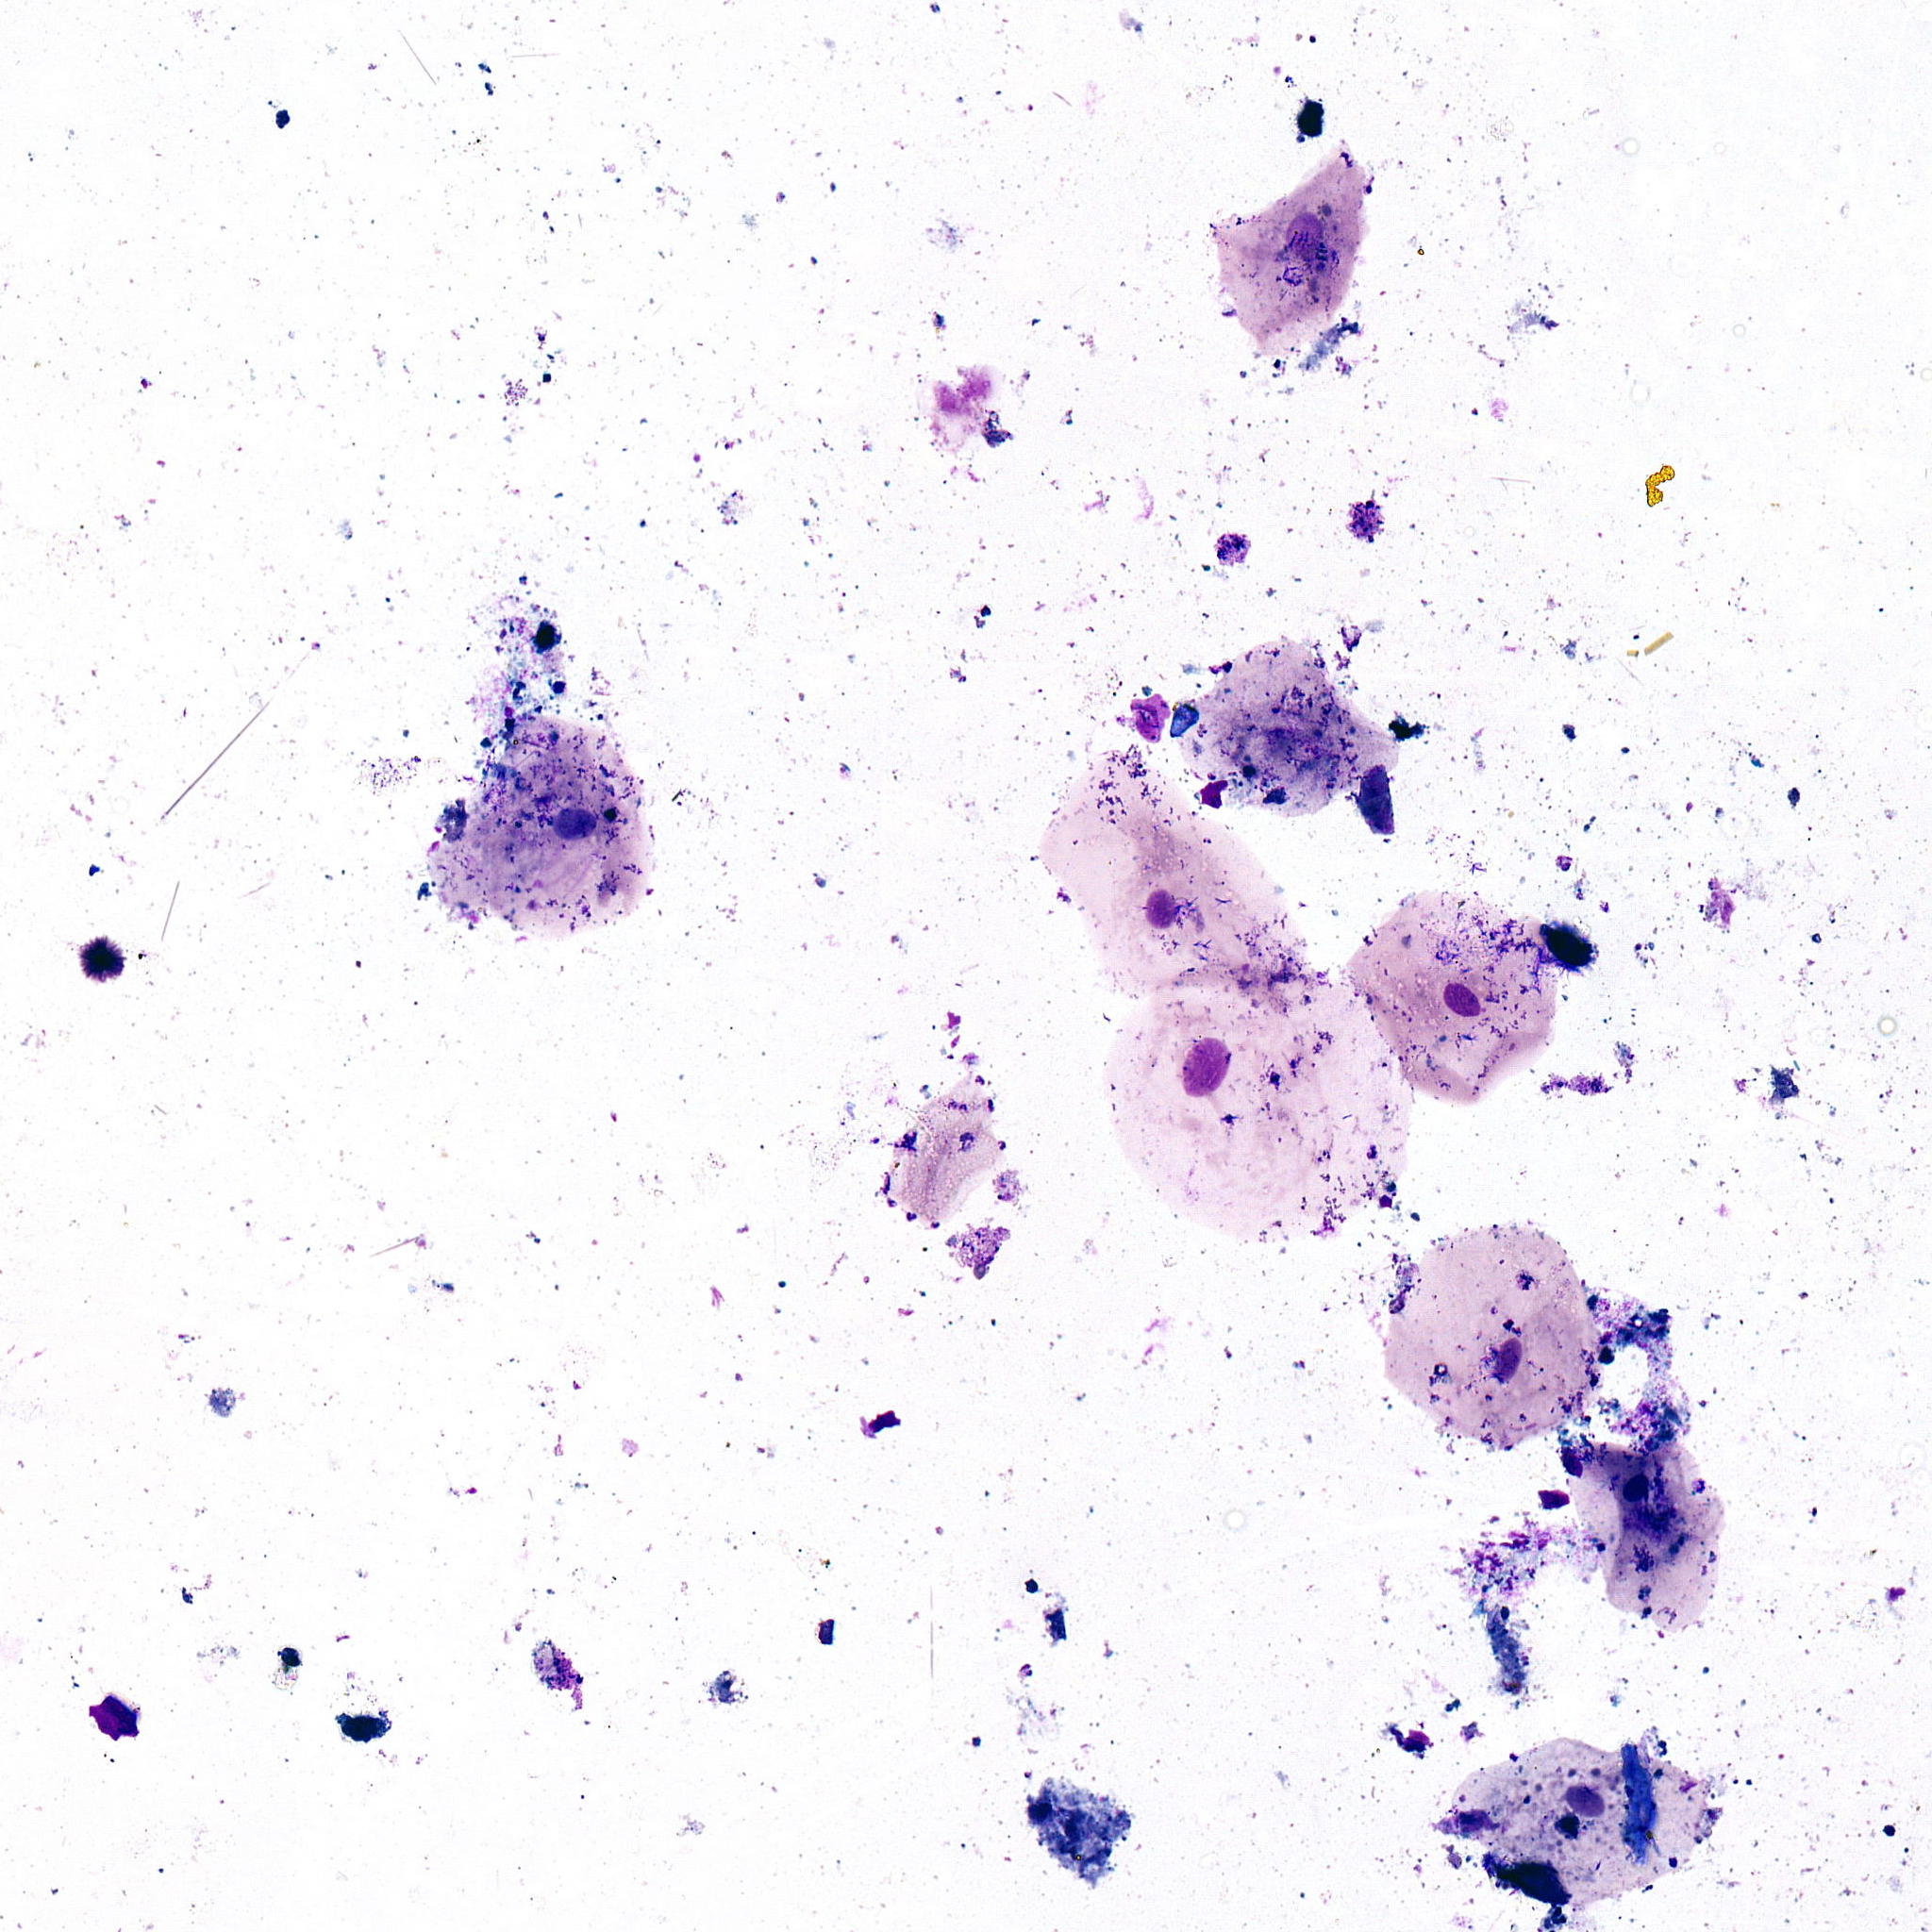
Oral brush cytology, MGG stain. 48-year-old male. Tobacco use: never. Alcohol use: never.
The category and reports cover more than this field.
Cytological category of the sample: I of IV, normal or benign squamous epithelial cells, no cytological atypia.
Patient's initial cytology report: Normal.
Review of this slide: NILM.
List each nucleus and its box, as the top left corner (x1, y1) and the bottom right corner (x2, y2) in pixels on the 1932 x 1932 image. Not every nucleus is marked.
Nuclei: x1=1287, y1=213, x2=1328, y2=273; x1=554, y1=808, x2=595, y2=838; x1=1145, y1=889, x2=1179, y2=931; x1=1443, y1=982, x2=1481, y2=1017; x1=1181, y1=1038, x2=1231, y2=1098; x1=1491, y1=1337, x2=1522, y2=1382; x1=1621, y1=1473, x2=1649, y2=1502; x1=1567, y1=1787, x2=1606, y2=1818